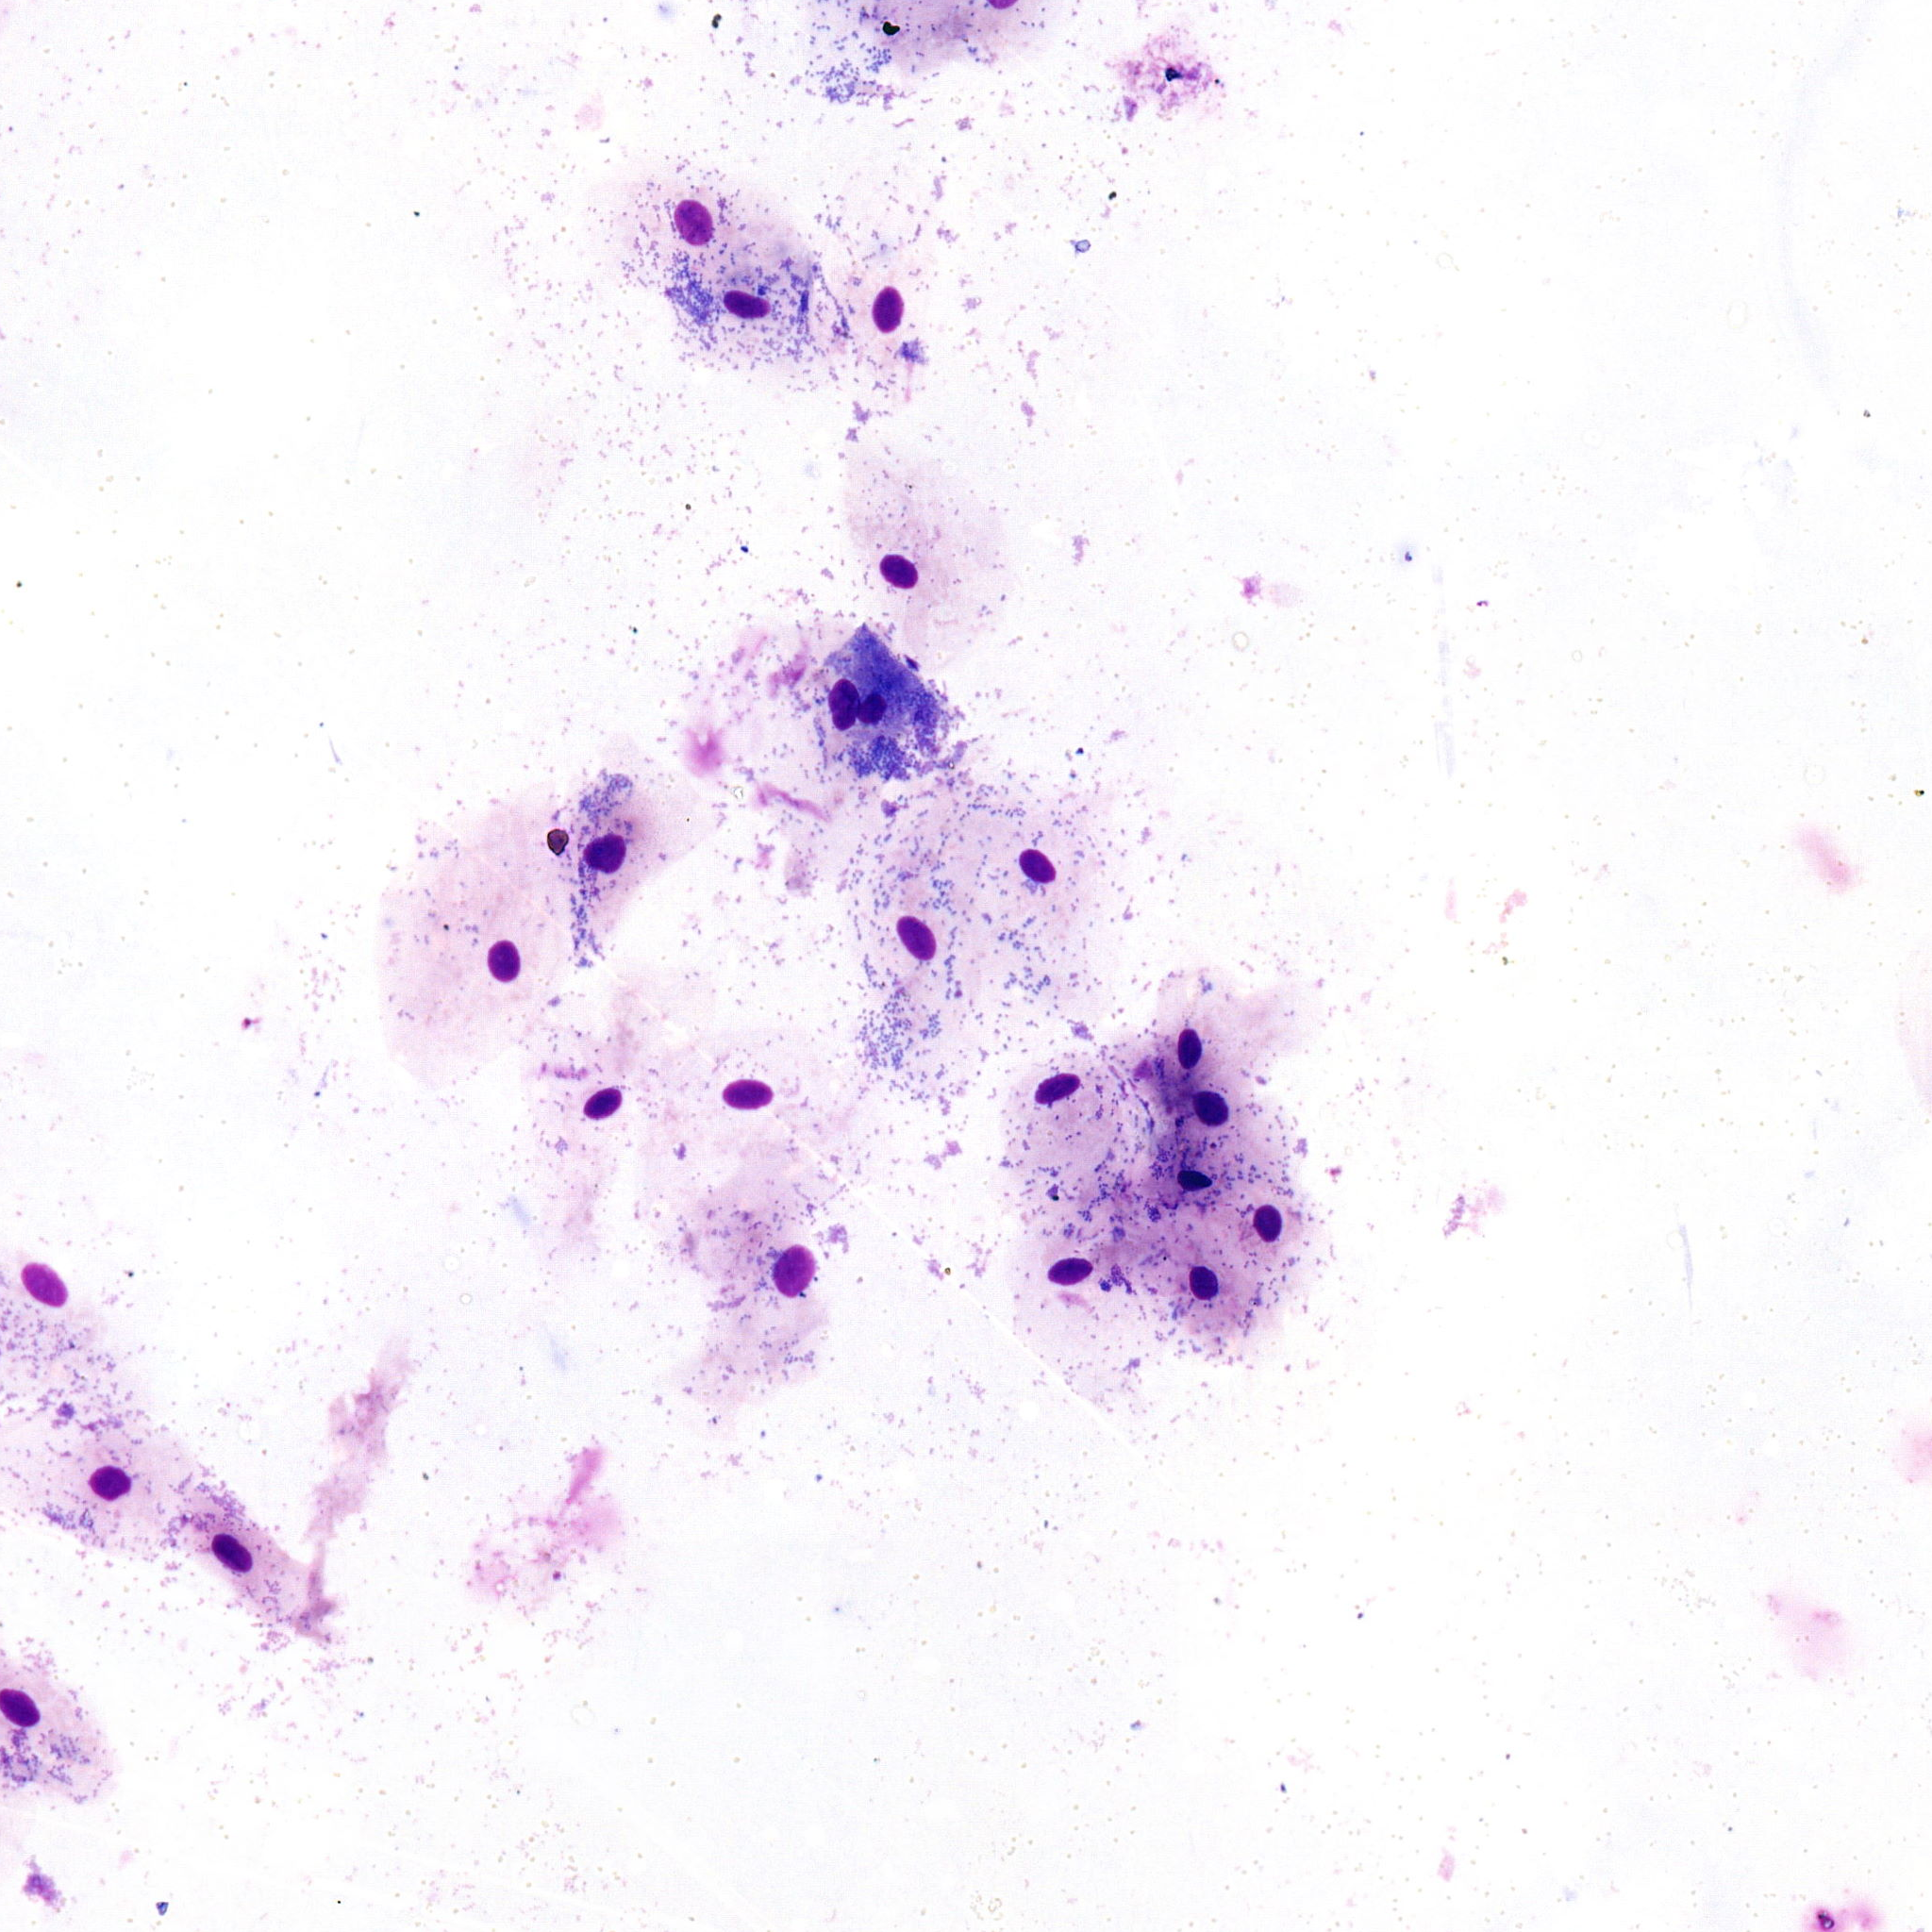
Oral exfoliative cytology (brush sample), MGG stain.
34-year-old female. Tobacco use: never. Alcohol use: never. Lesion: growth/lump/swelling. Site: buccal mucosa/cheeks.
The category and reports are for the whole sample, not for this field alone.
Sample category I (scale I to IV): benign squamous cells without atypia.
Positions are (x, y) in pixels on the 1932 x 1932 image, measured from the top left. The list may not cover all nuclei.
Nuclei: (694, 222); (747, 304); (887, 309); (899, 571); (844, 704); (872, 710); (605, 853); (1037, 866); (916, 937); (504, 960); (1190, 1048); (1057, 1088); (748, 1094); (602, 1103); (1211, 1108); (1195, 1182); (1267, 1223); (1070, 1271); (793, 1272); (1203, 1283); (109, 1482); (231, 1553); (20, 1708)
Original report on the patient: Mild lymphocytic infiltrate.
Later read of this slide: Normal.